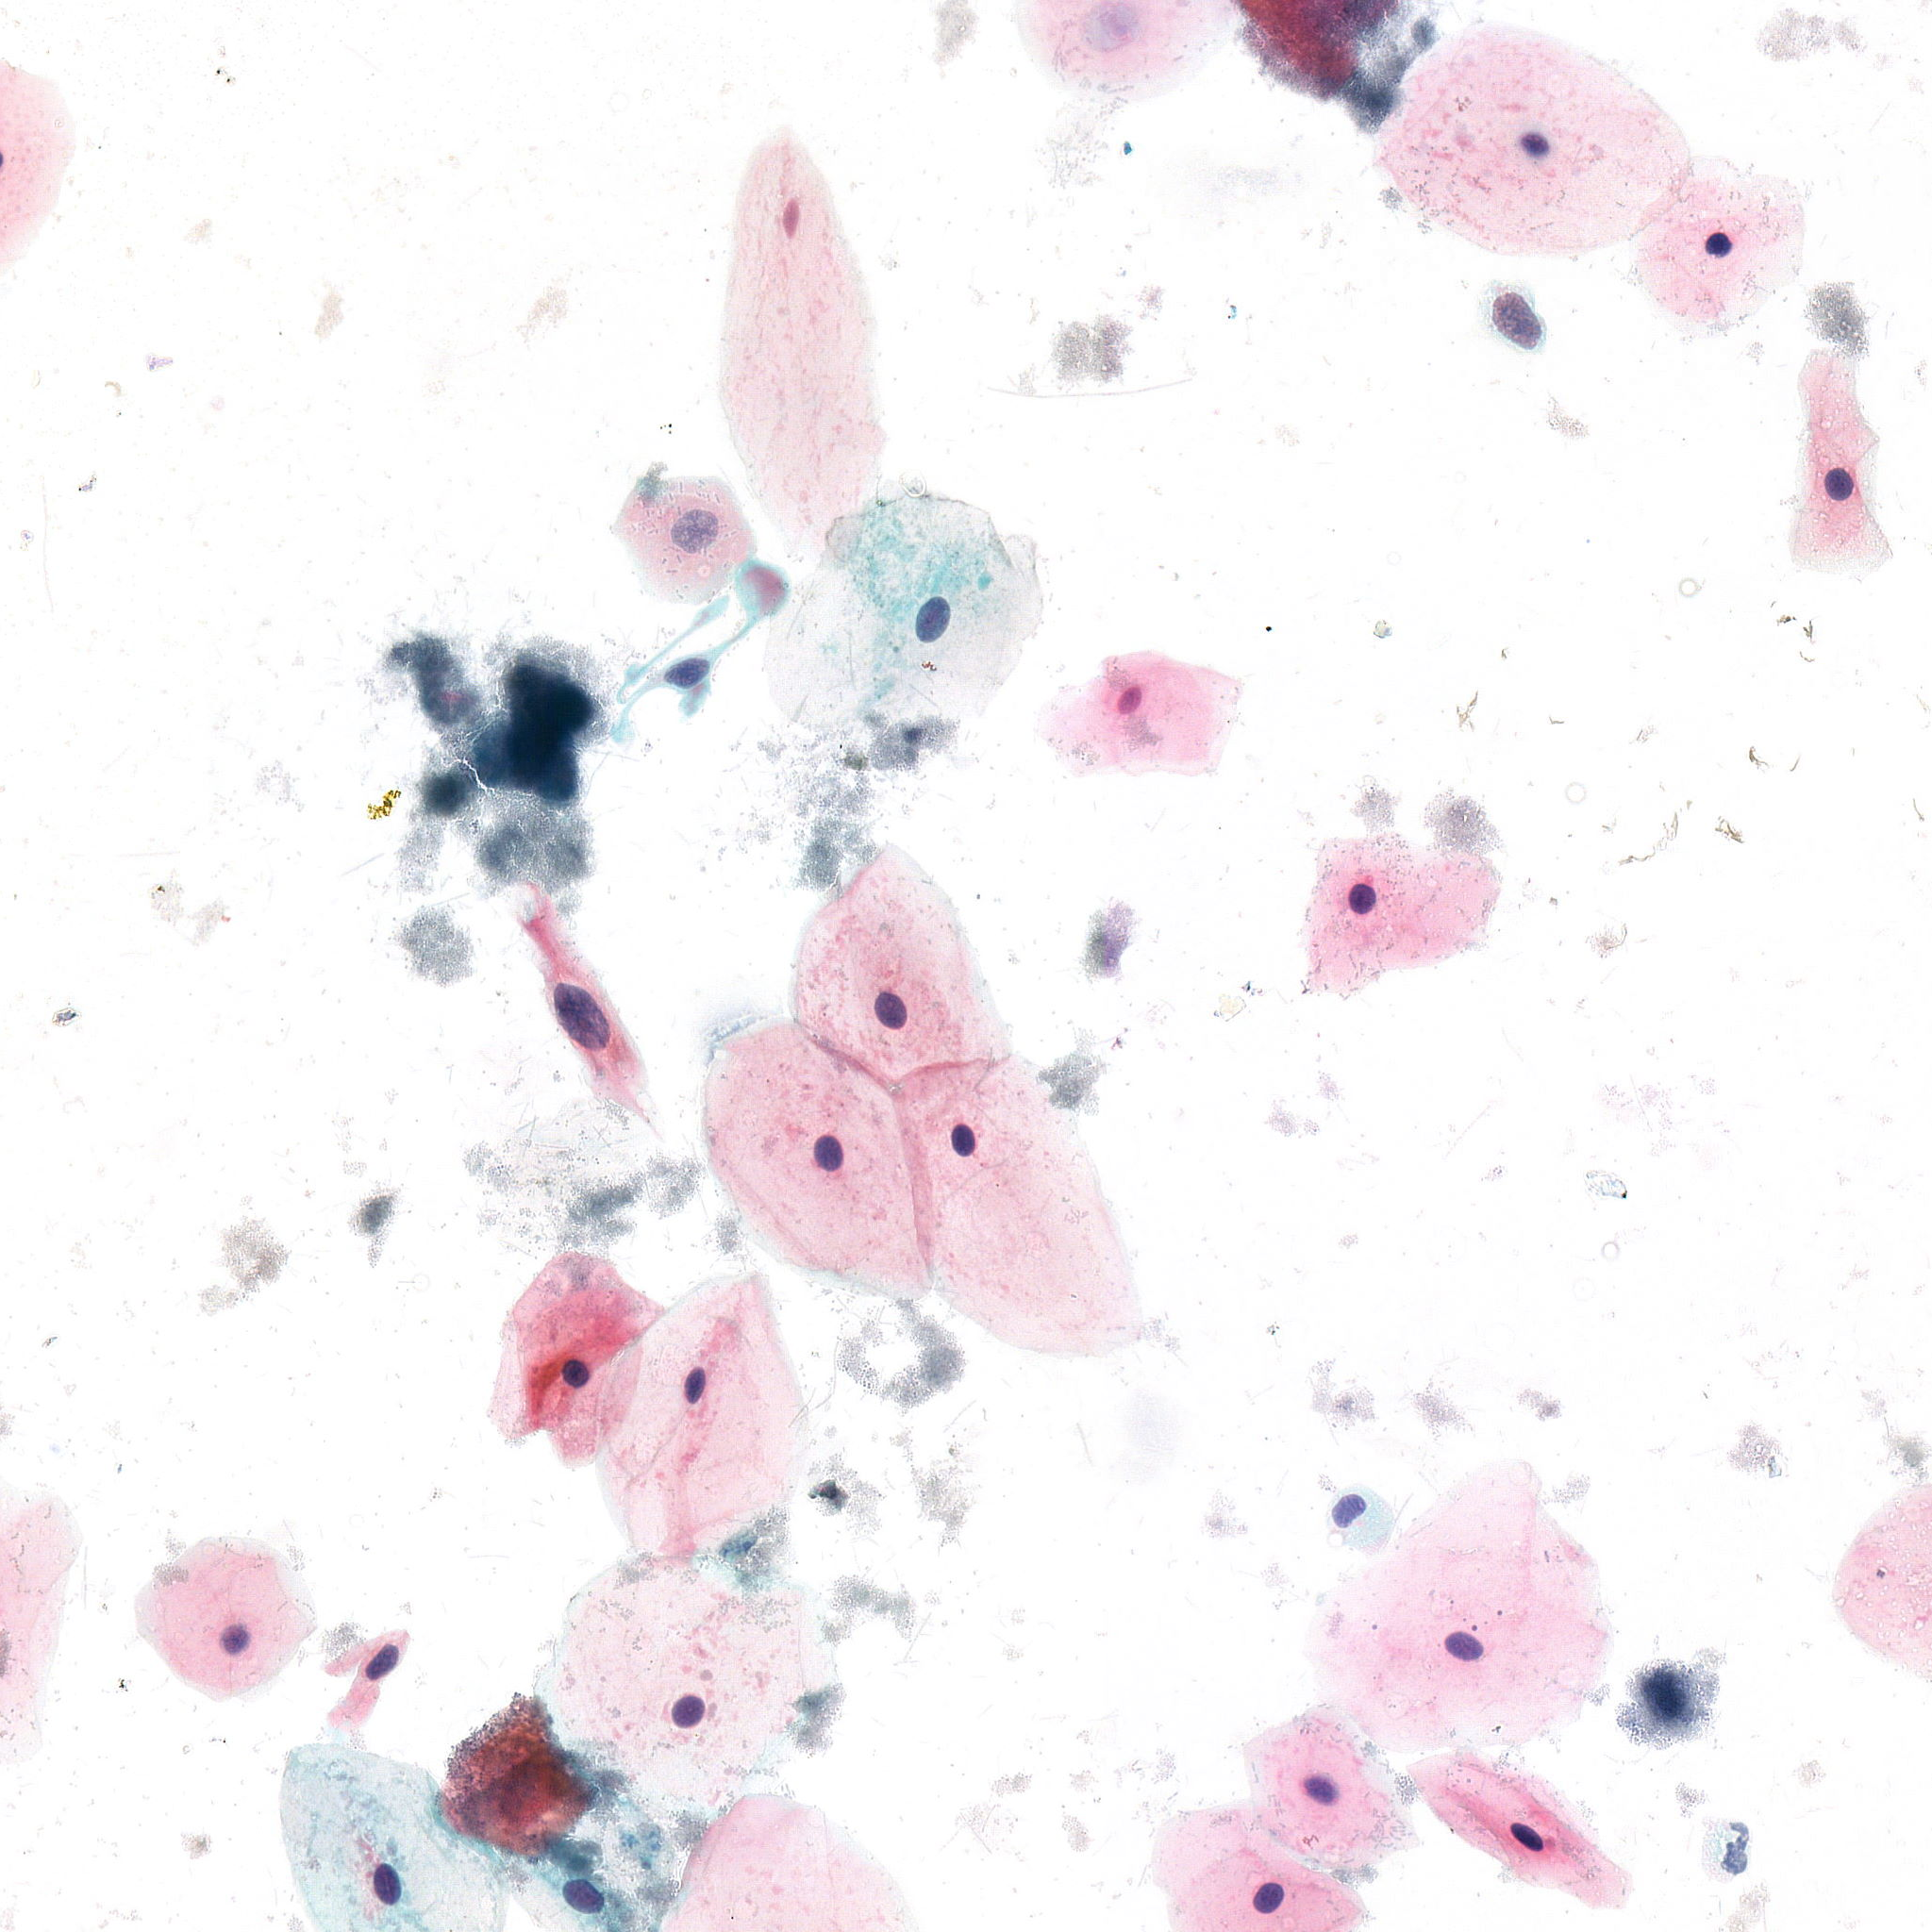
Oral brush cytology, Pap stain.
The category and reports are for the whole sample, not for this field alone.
Cytological category of the sample: II or III of IV, changes from mild to suspicious, short of a definite malignant diagnosis.
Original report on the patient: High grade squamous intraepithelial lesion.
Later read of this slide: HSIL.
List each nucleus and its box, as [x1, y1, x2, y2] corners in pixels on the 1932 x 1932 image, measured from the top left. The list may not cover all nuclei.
Nuclei: [1520, 133, 1549, 158]; [1704, 232, 1732, 258]; [1824, 466, 1854, 500]; [673, 508, 719, 554]; [916, 596, 950, 643]; [1116, 687, 1141, 713]; [1349, 884, 1376, 914]; [874, 992, 908, 1030]; [553, 982, 610, 1049]; [952, 1123, 975, 1158]; [812, 1135, 844, 1172]; [563, 1359, 590, 1389]; [685, 1366, 706, 1403]; [222, 1624, 250, 1655]; [1443, 1630, 1484, 1660]; [671, 1696, 707, 1729]; [1304, 1777, 1338, 1803]; [1510, 1824, 1542, 1851]; [374, 1863, 403, 1906]; [563, 1879, 603, 1913]; [1253, 1882, 1284, 1913]